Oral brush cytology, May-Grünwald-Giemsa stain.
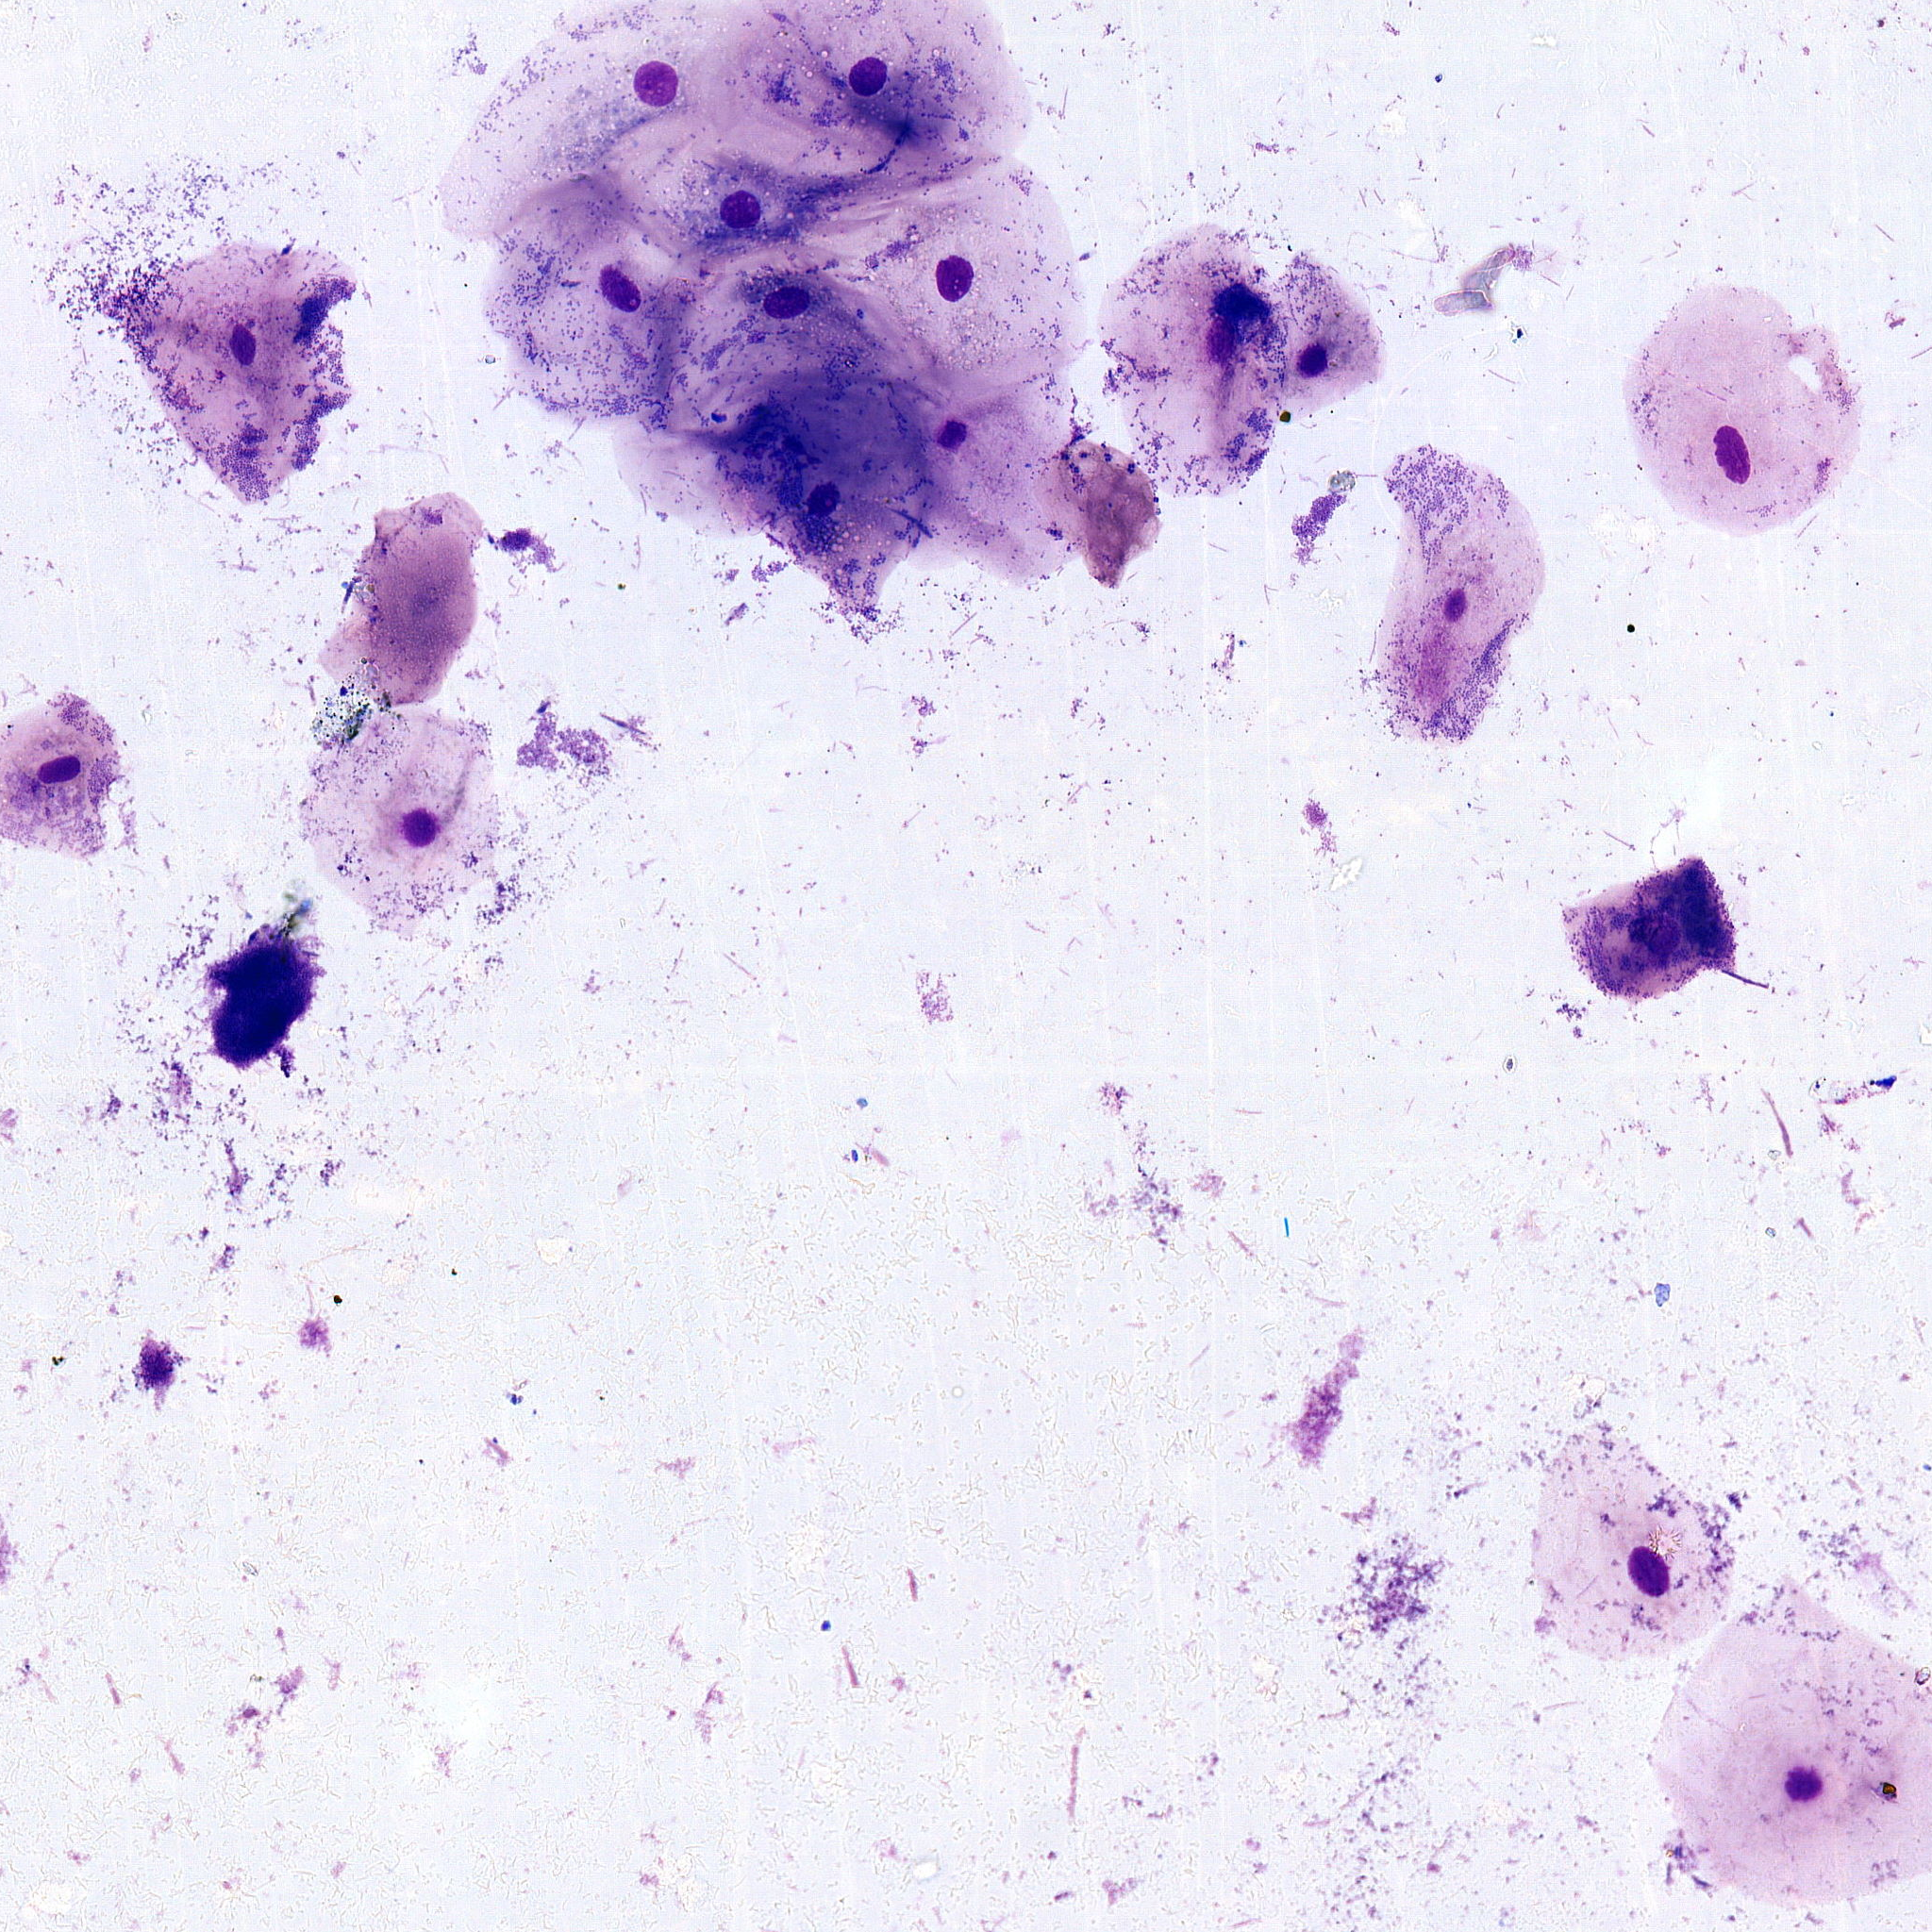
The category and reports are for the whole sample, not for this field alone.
Sample category I (scale I to IV): benign squamous cells without atypia.
First report, for the patient: Normal.
Second report, for this slide: NILM.
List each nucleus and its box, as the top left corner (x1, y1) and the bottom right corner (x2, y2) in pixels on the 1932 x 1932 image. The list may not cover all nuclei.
Nuclei: x1=847, y1=56, x2=888, y2=96; x1=633, y1=60, x2=678, y2=107; x1=719, y1=190, x2=761, y2=229; x1=935, y1=255, x2=974, y2=301; x1=599, y1=264, x2=641, y2=311; x1=762, y1=285, x2=811, y2=319; x1=1205, y1=317, x2=1233, y2=363; x1=228, y1=325, x2=257, y2=366; x1=1295, y1=341, x2=1329, y2=377; x1=935, y1=419, x2=968, y2=450; x1=1713, y1=425, x2=1750, y2=483; x1=805, y1=482, x2=840, y2=520; x1=1442, y1=588, x2=1468, y2=622; x1=37, y1=754, x2=82, y2=785; x1=400, y1=808, x2=440, y2=847; x1=1626, y1=1545, x2=1670, y2=1596; x1=1784, y1=1765, x2=1823, y2=1802